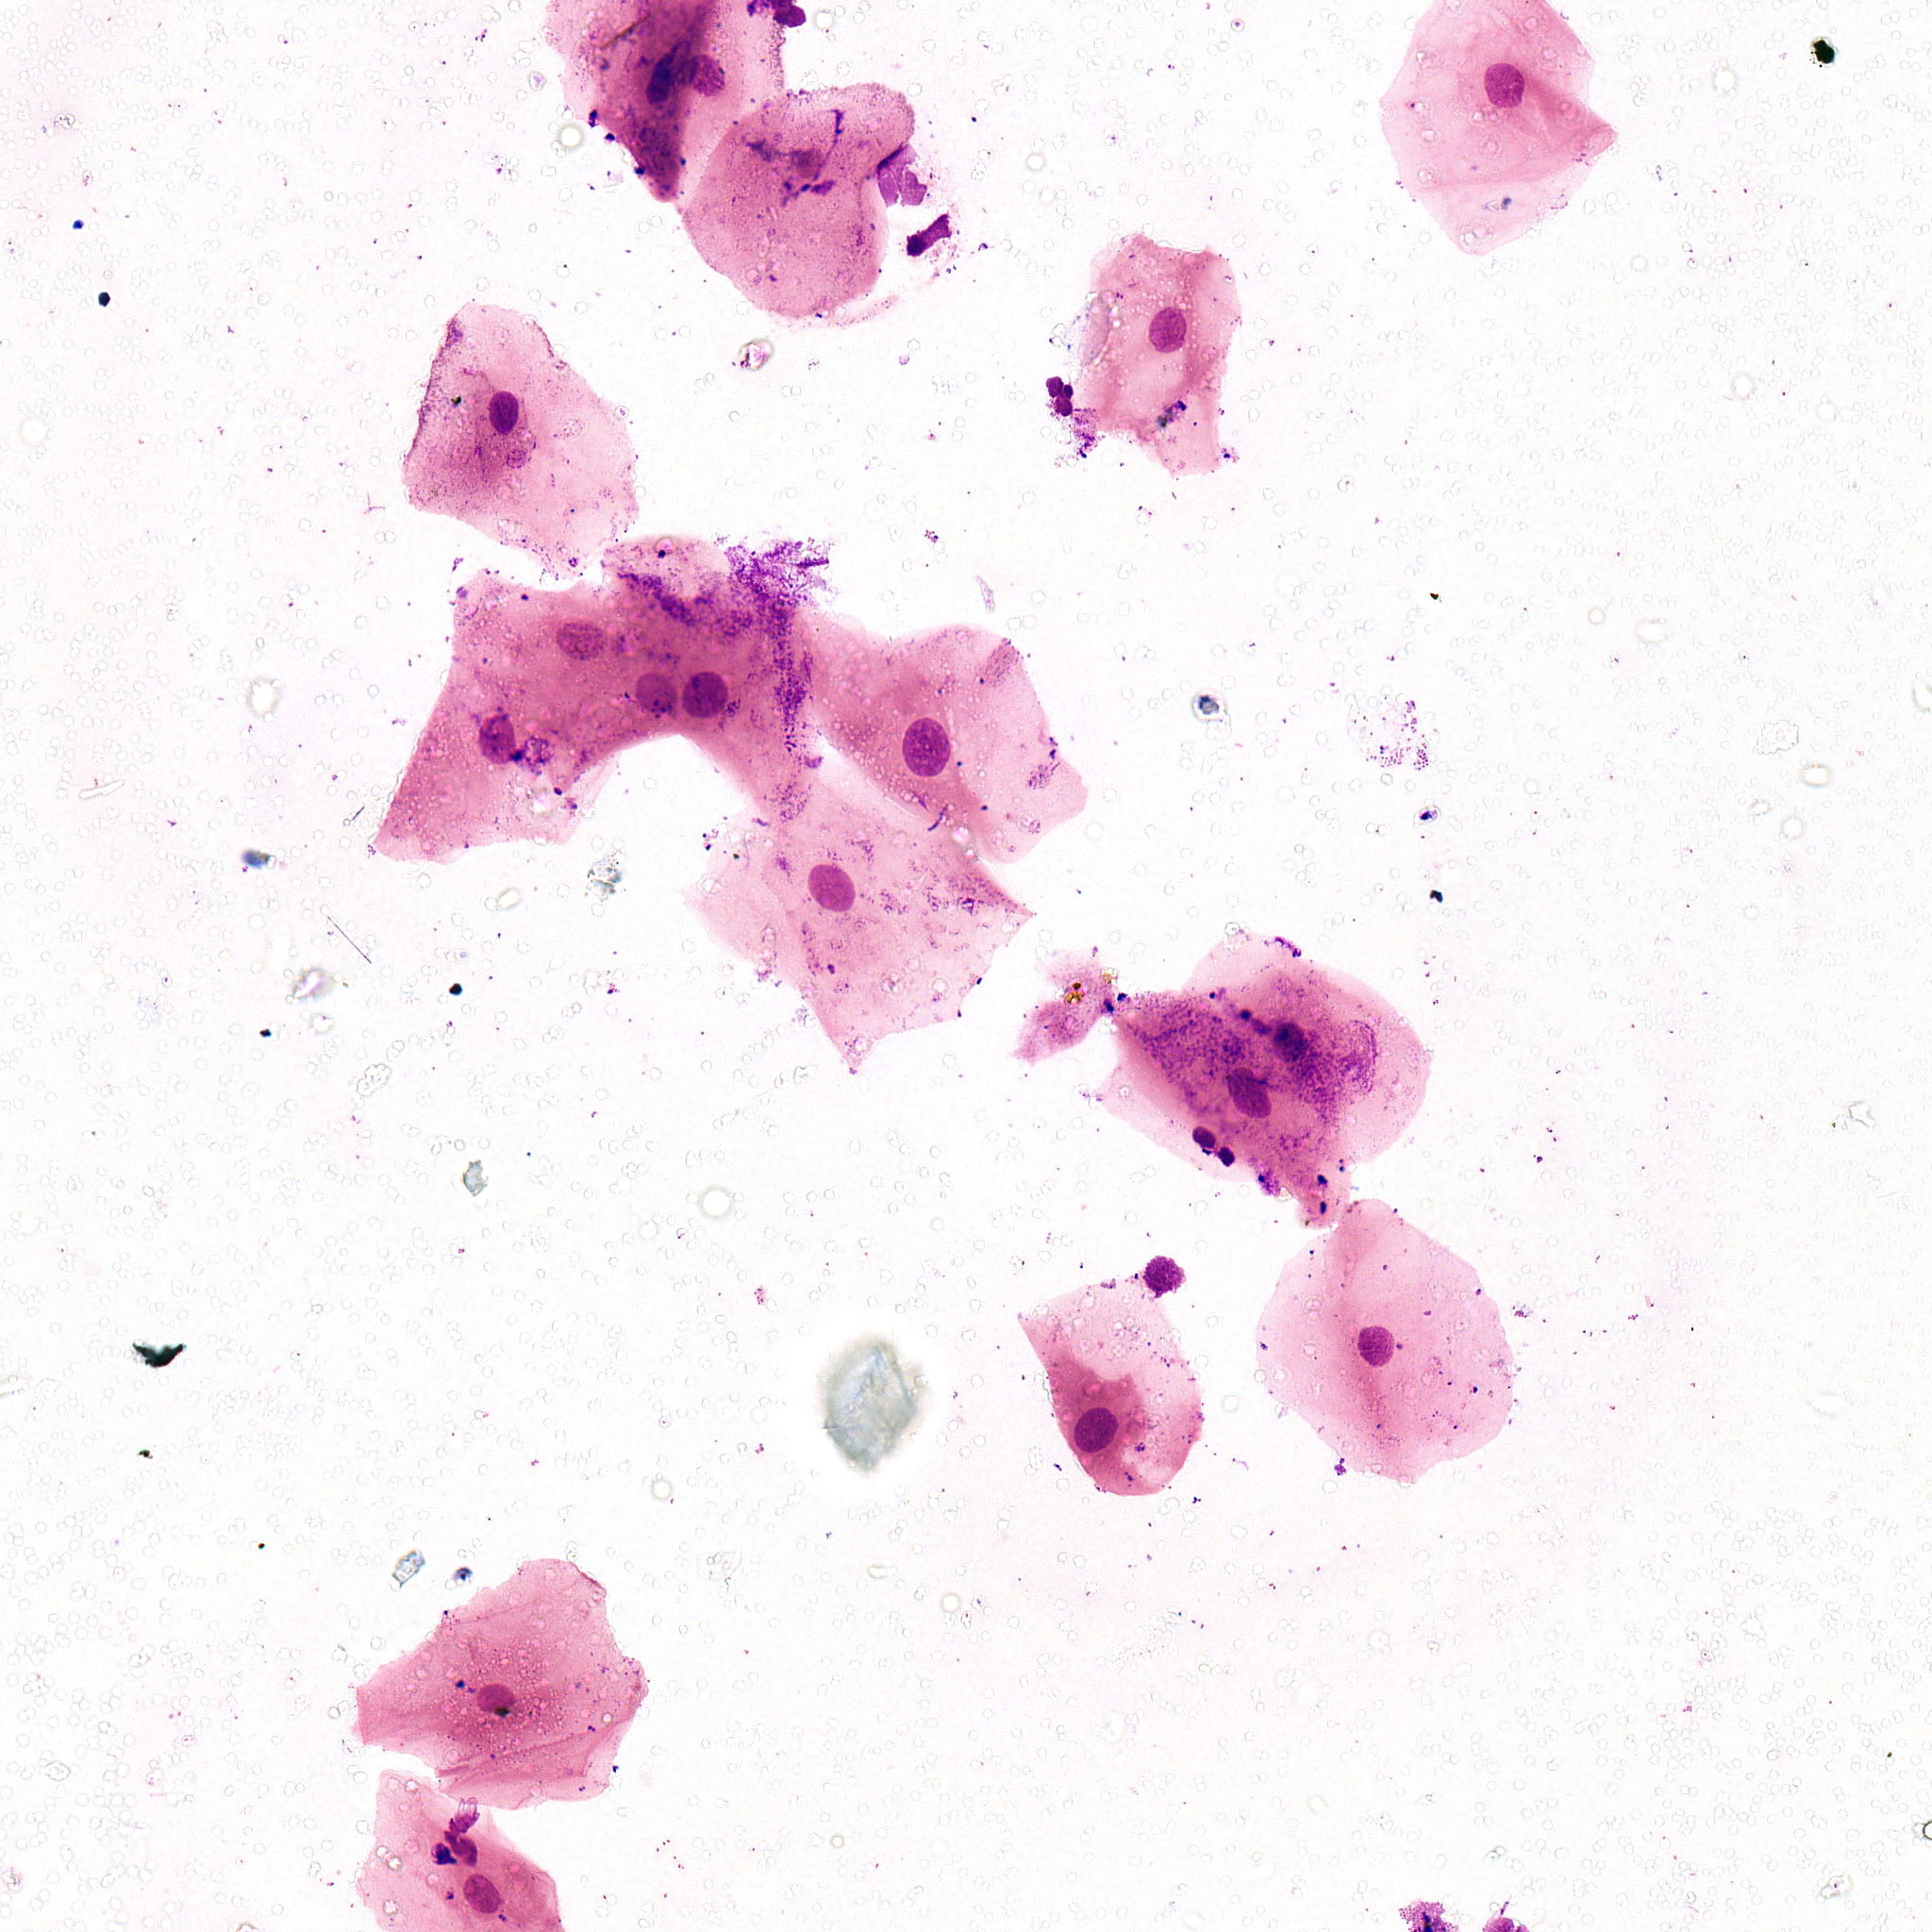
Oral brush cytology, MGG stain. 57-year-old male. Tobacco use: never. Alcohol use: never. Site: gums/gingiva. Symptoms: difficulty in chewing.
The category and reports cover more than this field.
Sample category I (scale I to IV): benign squamous cells without atypia.
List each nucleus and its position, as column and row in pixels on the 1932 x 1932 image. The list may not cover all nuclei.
Nuclei: column 704, row 75; column 1504, row 85; column 809, row 164; column 1167, row 329; column 503, row 412; column 579, row 640; column 656, row 693; column 704, row 694; column 497, row 737; column 926, row 747; column 831, row 888; column 1290, row 1042; column 1249, row 1095; column 1376, row 1346; column 1095, row 1430; column 497, row 1698; column 482, row 1893
Original report on the patient: Normal.
Later read of this slide: Inflammation.